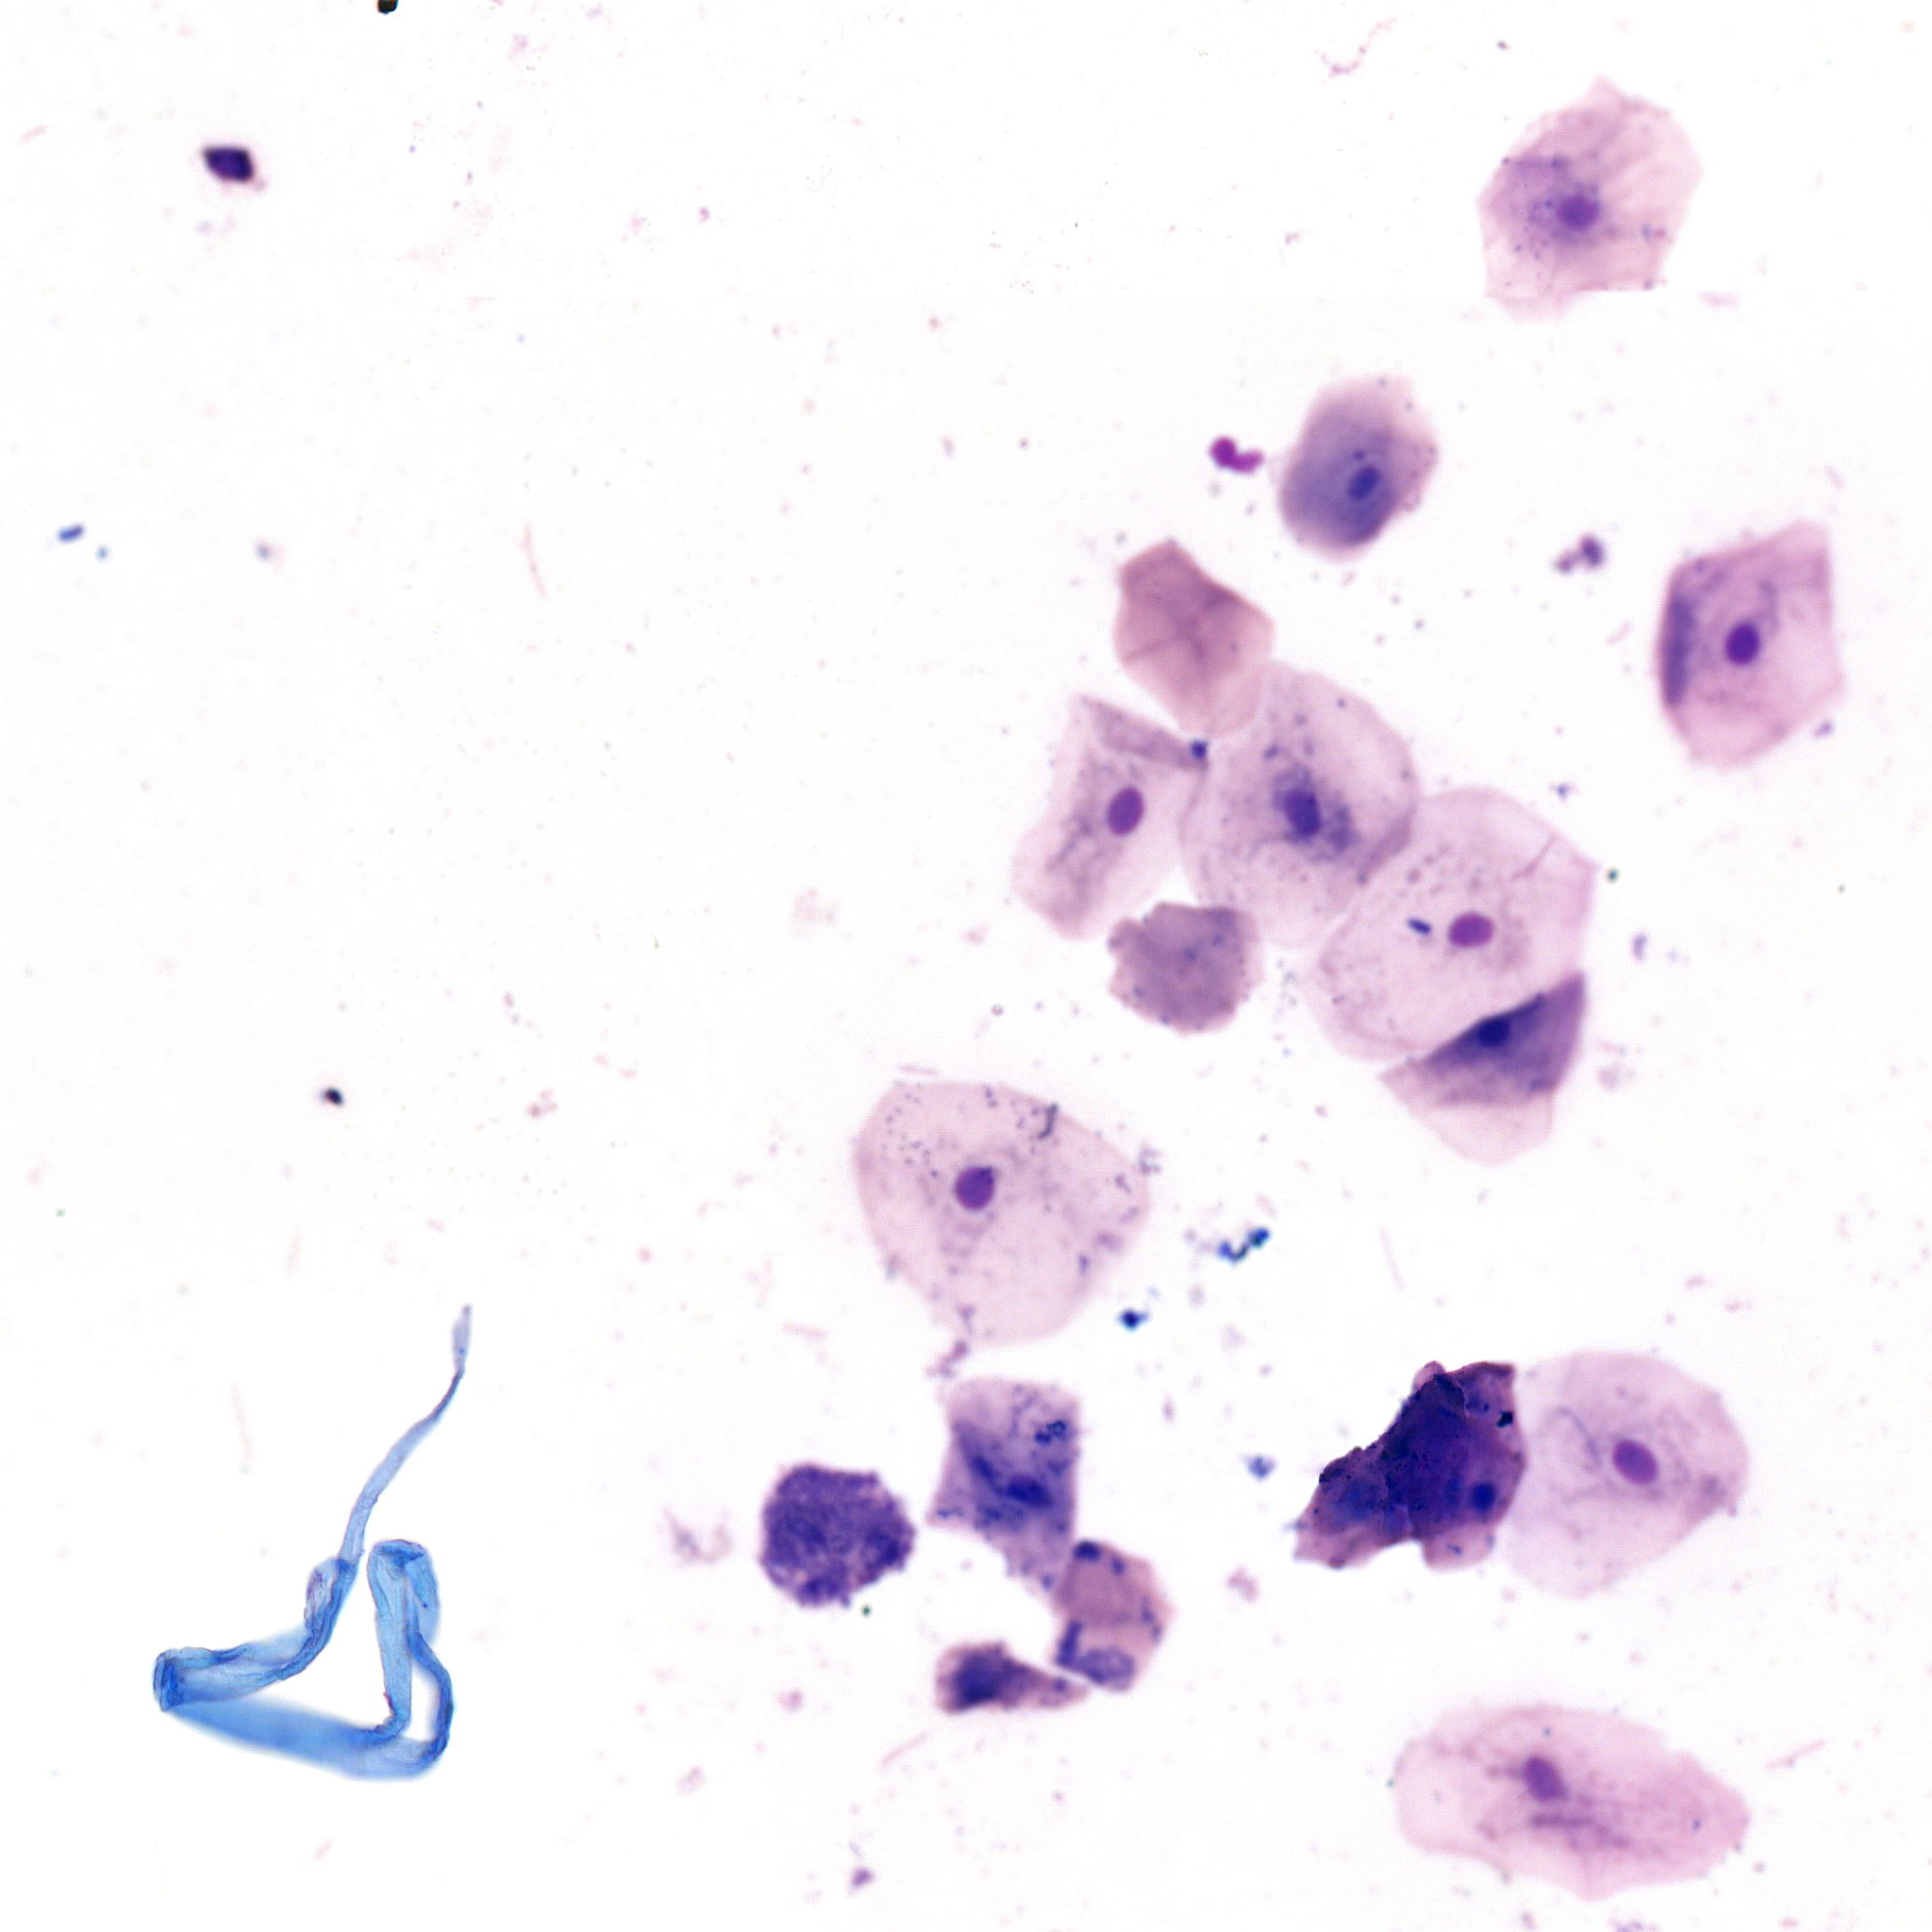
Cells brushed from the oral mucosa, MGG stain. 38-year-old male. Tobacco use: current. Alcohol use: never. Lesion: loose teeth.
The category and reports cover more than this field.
Cytological category of the sample: I of IV, normal or benign squamous epithelial cells, no cytological atypia.
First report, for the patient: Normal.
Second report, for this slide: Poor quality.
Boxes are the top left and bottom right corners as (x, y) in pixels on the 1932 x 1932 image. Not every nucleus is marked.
Nuclei: (1557, 196), (1599, 229); (1348, 465), (1381, 500); (1723, 619), (1759, 664); (1105, 787), (1144, 834); (1284, 788), (1322, 840); (1448, 910), (1493, 947); (954, 1166), (995, 1209); (1609, 1438), (1659, 1485); (1011, 1474), (1053, 1509); (1520, 1757), (1562, 1802)